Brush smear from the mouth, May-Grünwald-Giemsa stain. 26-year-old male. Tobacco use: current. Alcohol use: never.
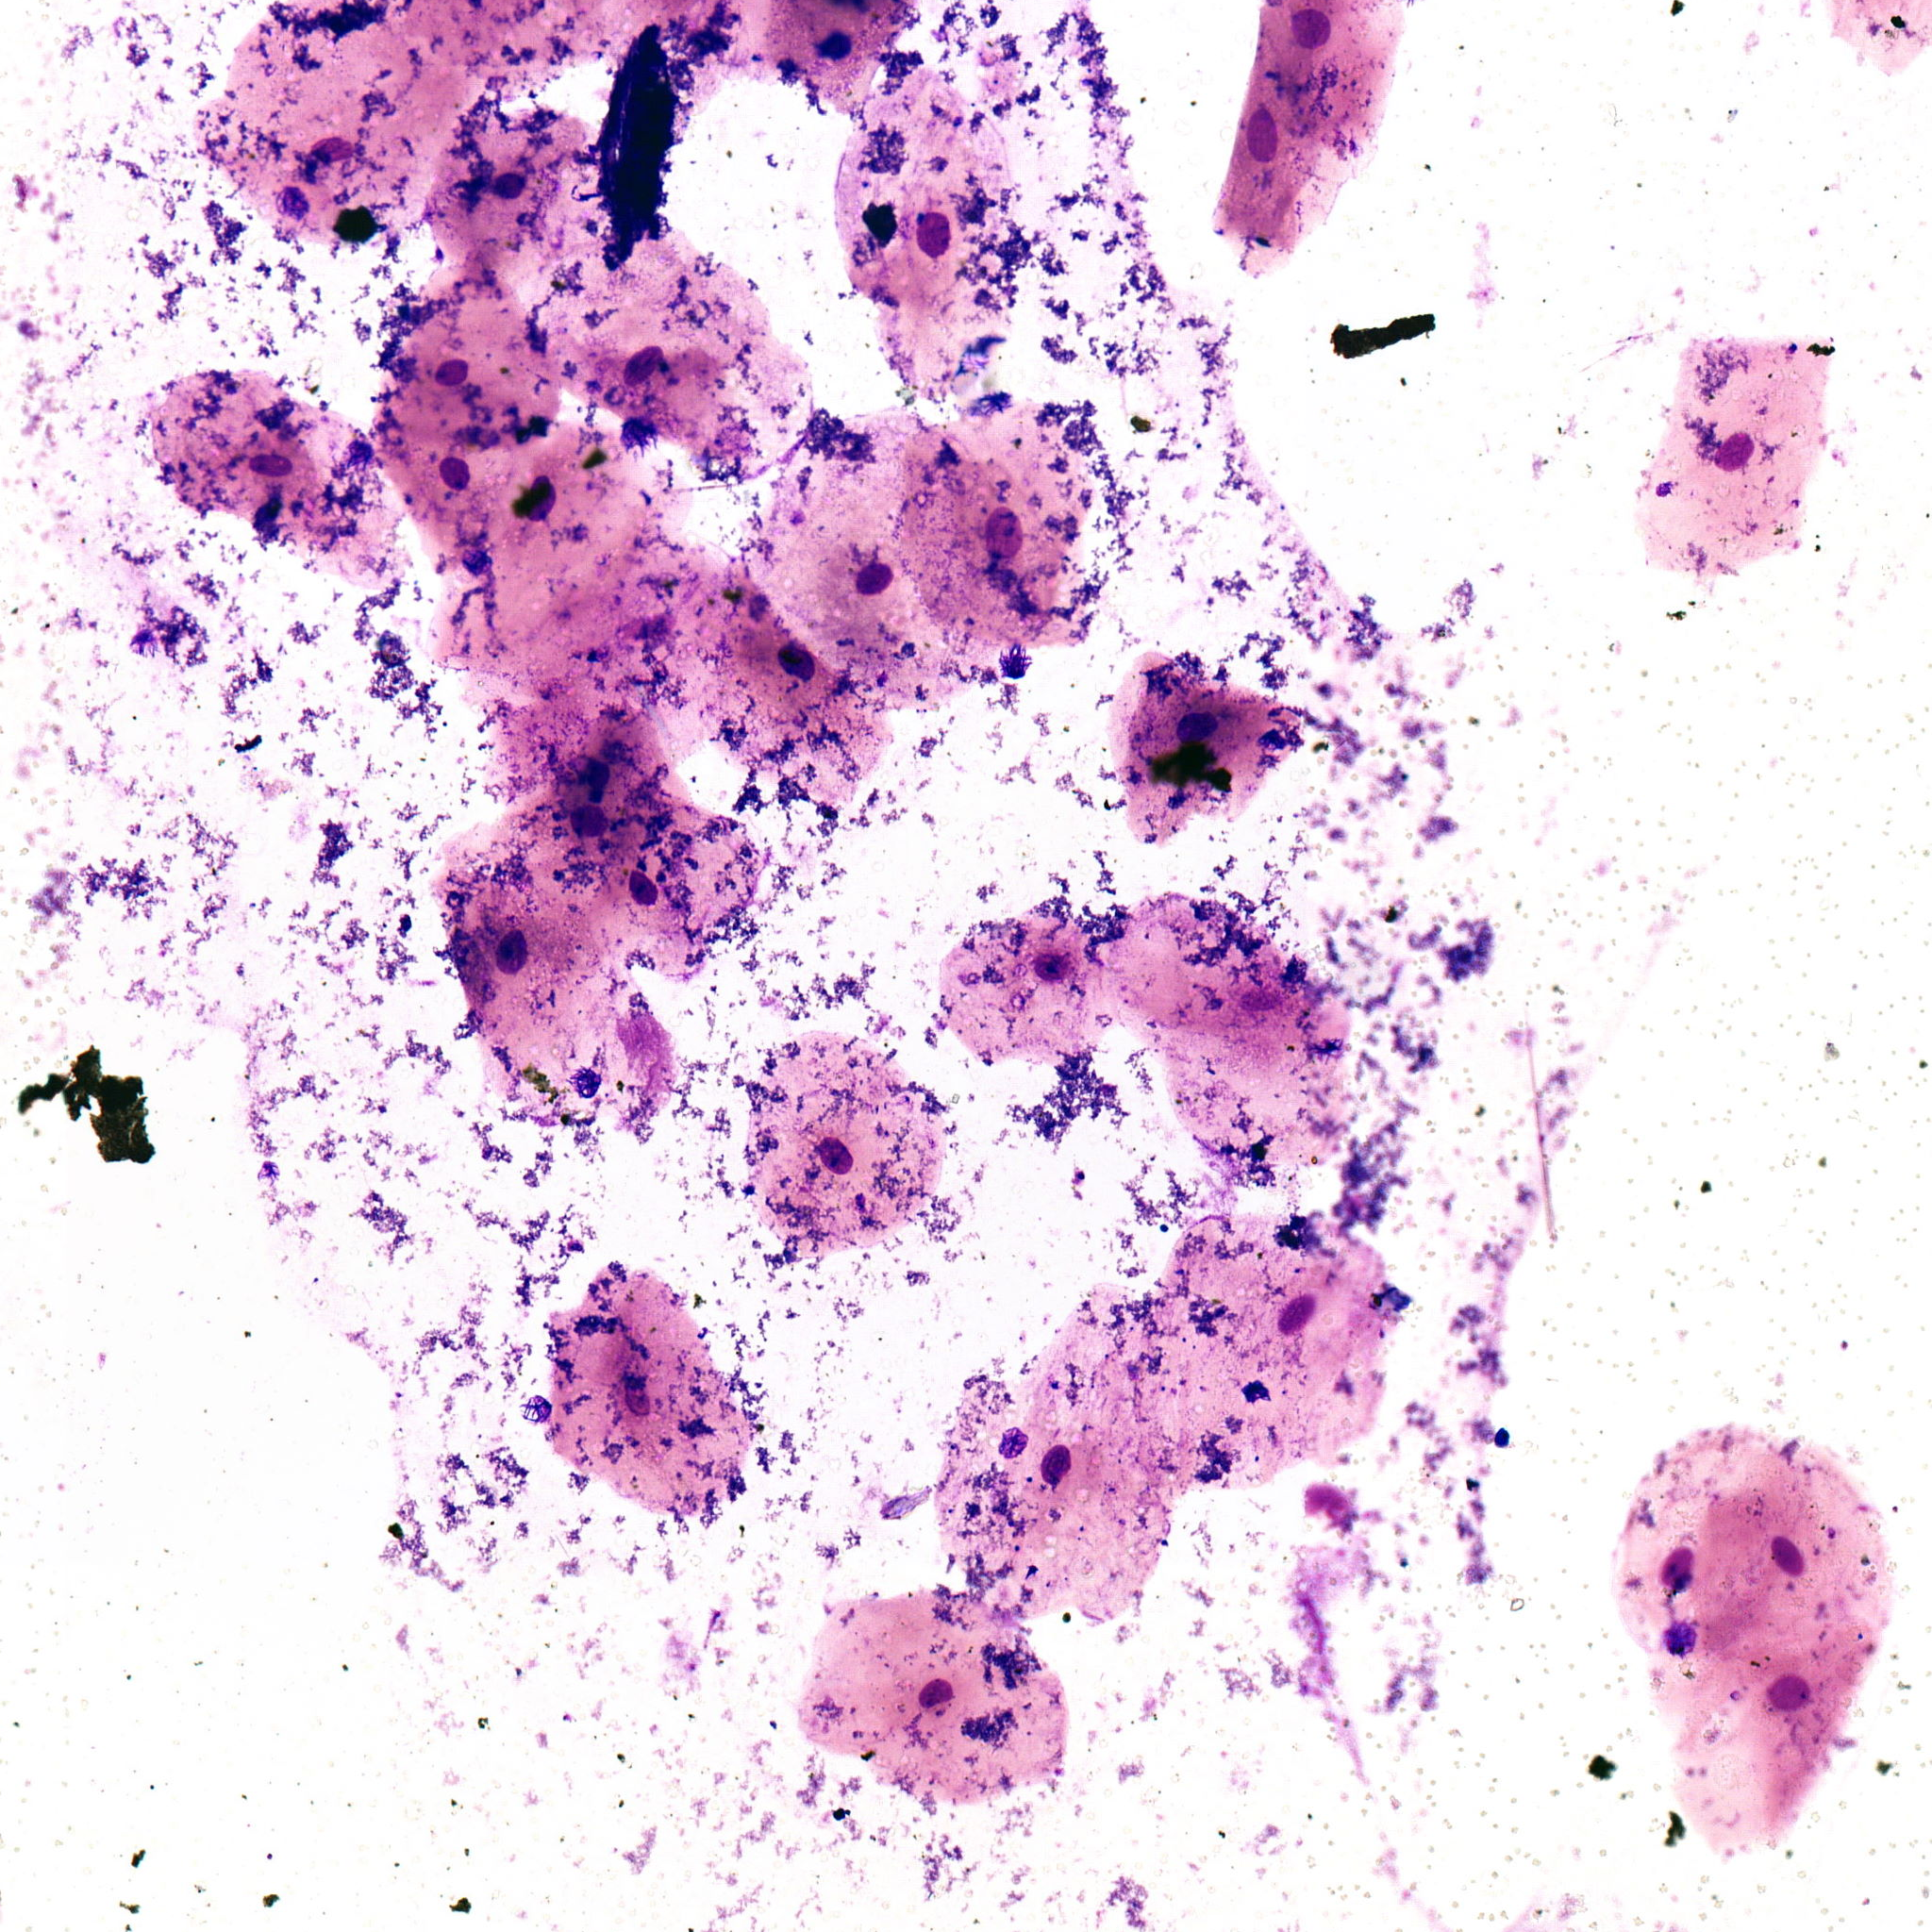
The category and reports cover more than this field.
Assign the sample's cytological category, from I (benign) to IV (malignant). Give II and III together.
Category I: benign squamous cells without atypia.
Original report on the patient: Normal.
Later read of this slide: NILM.
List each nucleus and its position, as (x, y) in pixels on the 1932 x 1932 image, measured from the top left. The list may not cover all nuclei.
Nuclei: (1310, 28); (834, 45); (1260, 135); (508, 186); (933, 234); (646, 366); (450, 372); (1733, 451); (270, 465); (454, 474); (533, 498); (1005, 532); (874, 577); (796, 661); (1196, 728); (589, 820); (642, 887); (511, 951); (1049, 968); (1260, 1000); (834, 1155); (1296, 1314); (1056, 1466); (1787, 1556); (1677, 1569); (1788, 1692); (936, 1695)